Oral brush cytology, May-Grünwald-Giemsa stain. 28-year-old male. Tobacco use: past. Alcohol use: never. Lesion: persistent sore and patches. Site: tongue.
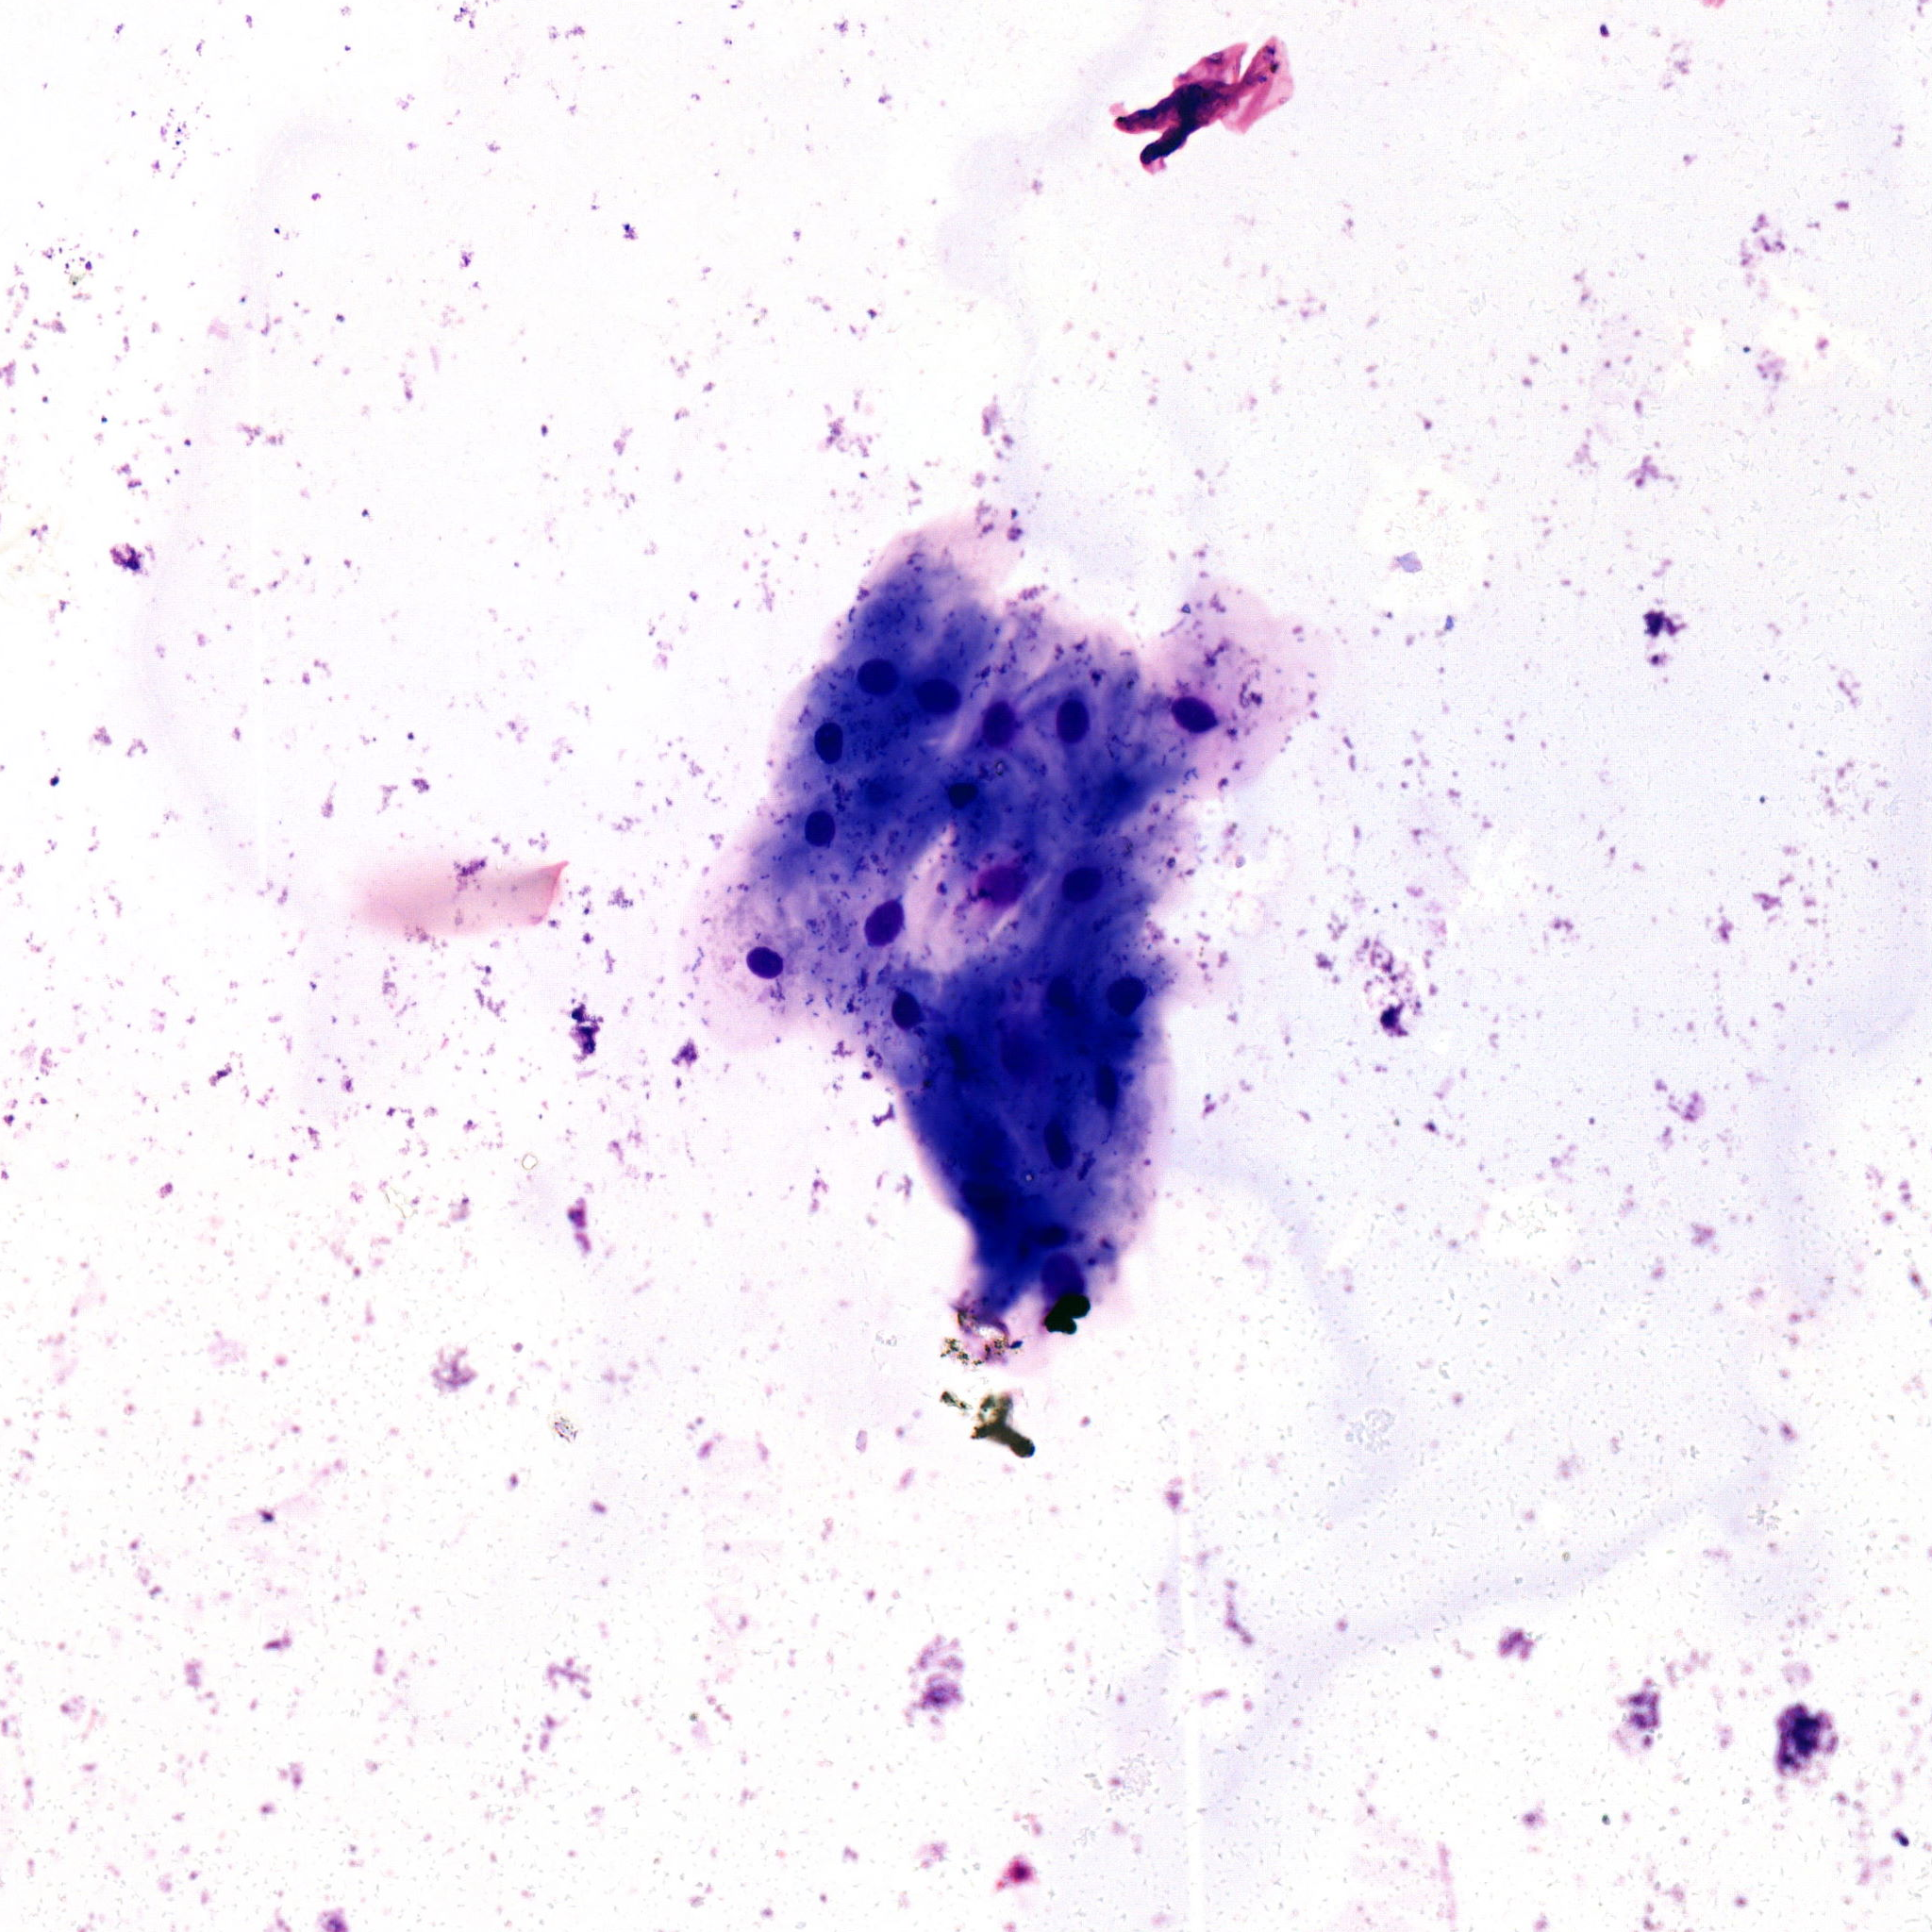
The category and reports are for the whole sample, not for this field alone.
Cytological category of the sample: I of IV, benign squamous cells without atypia.
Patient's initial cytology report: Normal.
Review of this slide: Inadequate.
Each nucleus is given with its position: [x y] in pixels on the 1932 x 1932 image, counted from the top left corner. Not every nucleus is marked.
Nuclei: [878 677]; [937 697]; [1194 714]; [1072 720]; [999 724]; [829 742]; [962 796]; [819 828]; [1082 885]; [883 922]; [765 962]; [1127 996]; [907 1009]; [1108 1087]; [1058 1147]